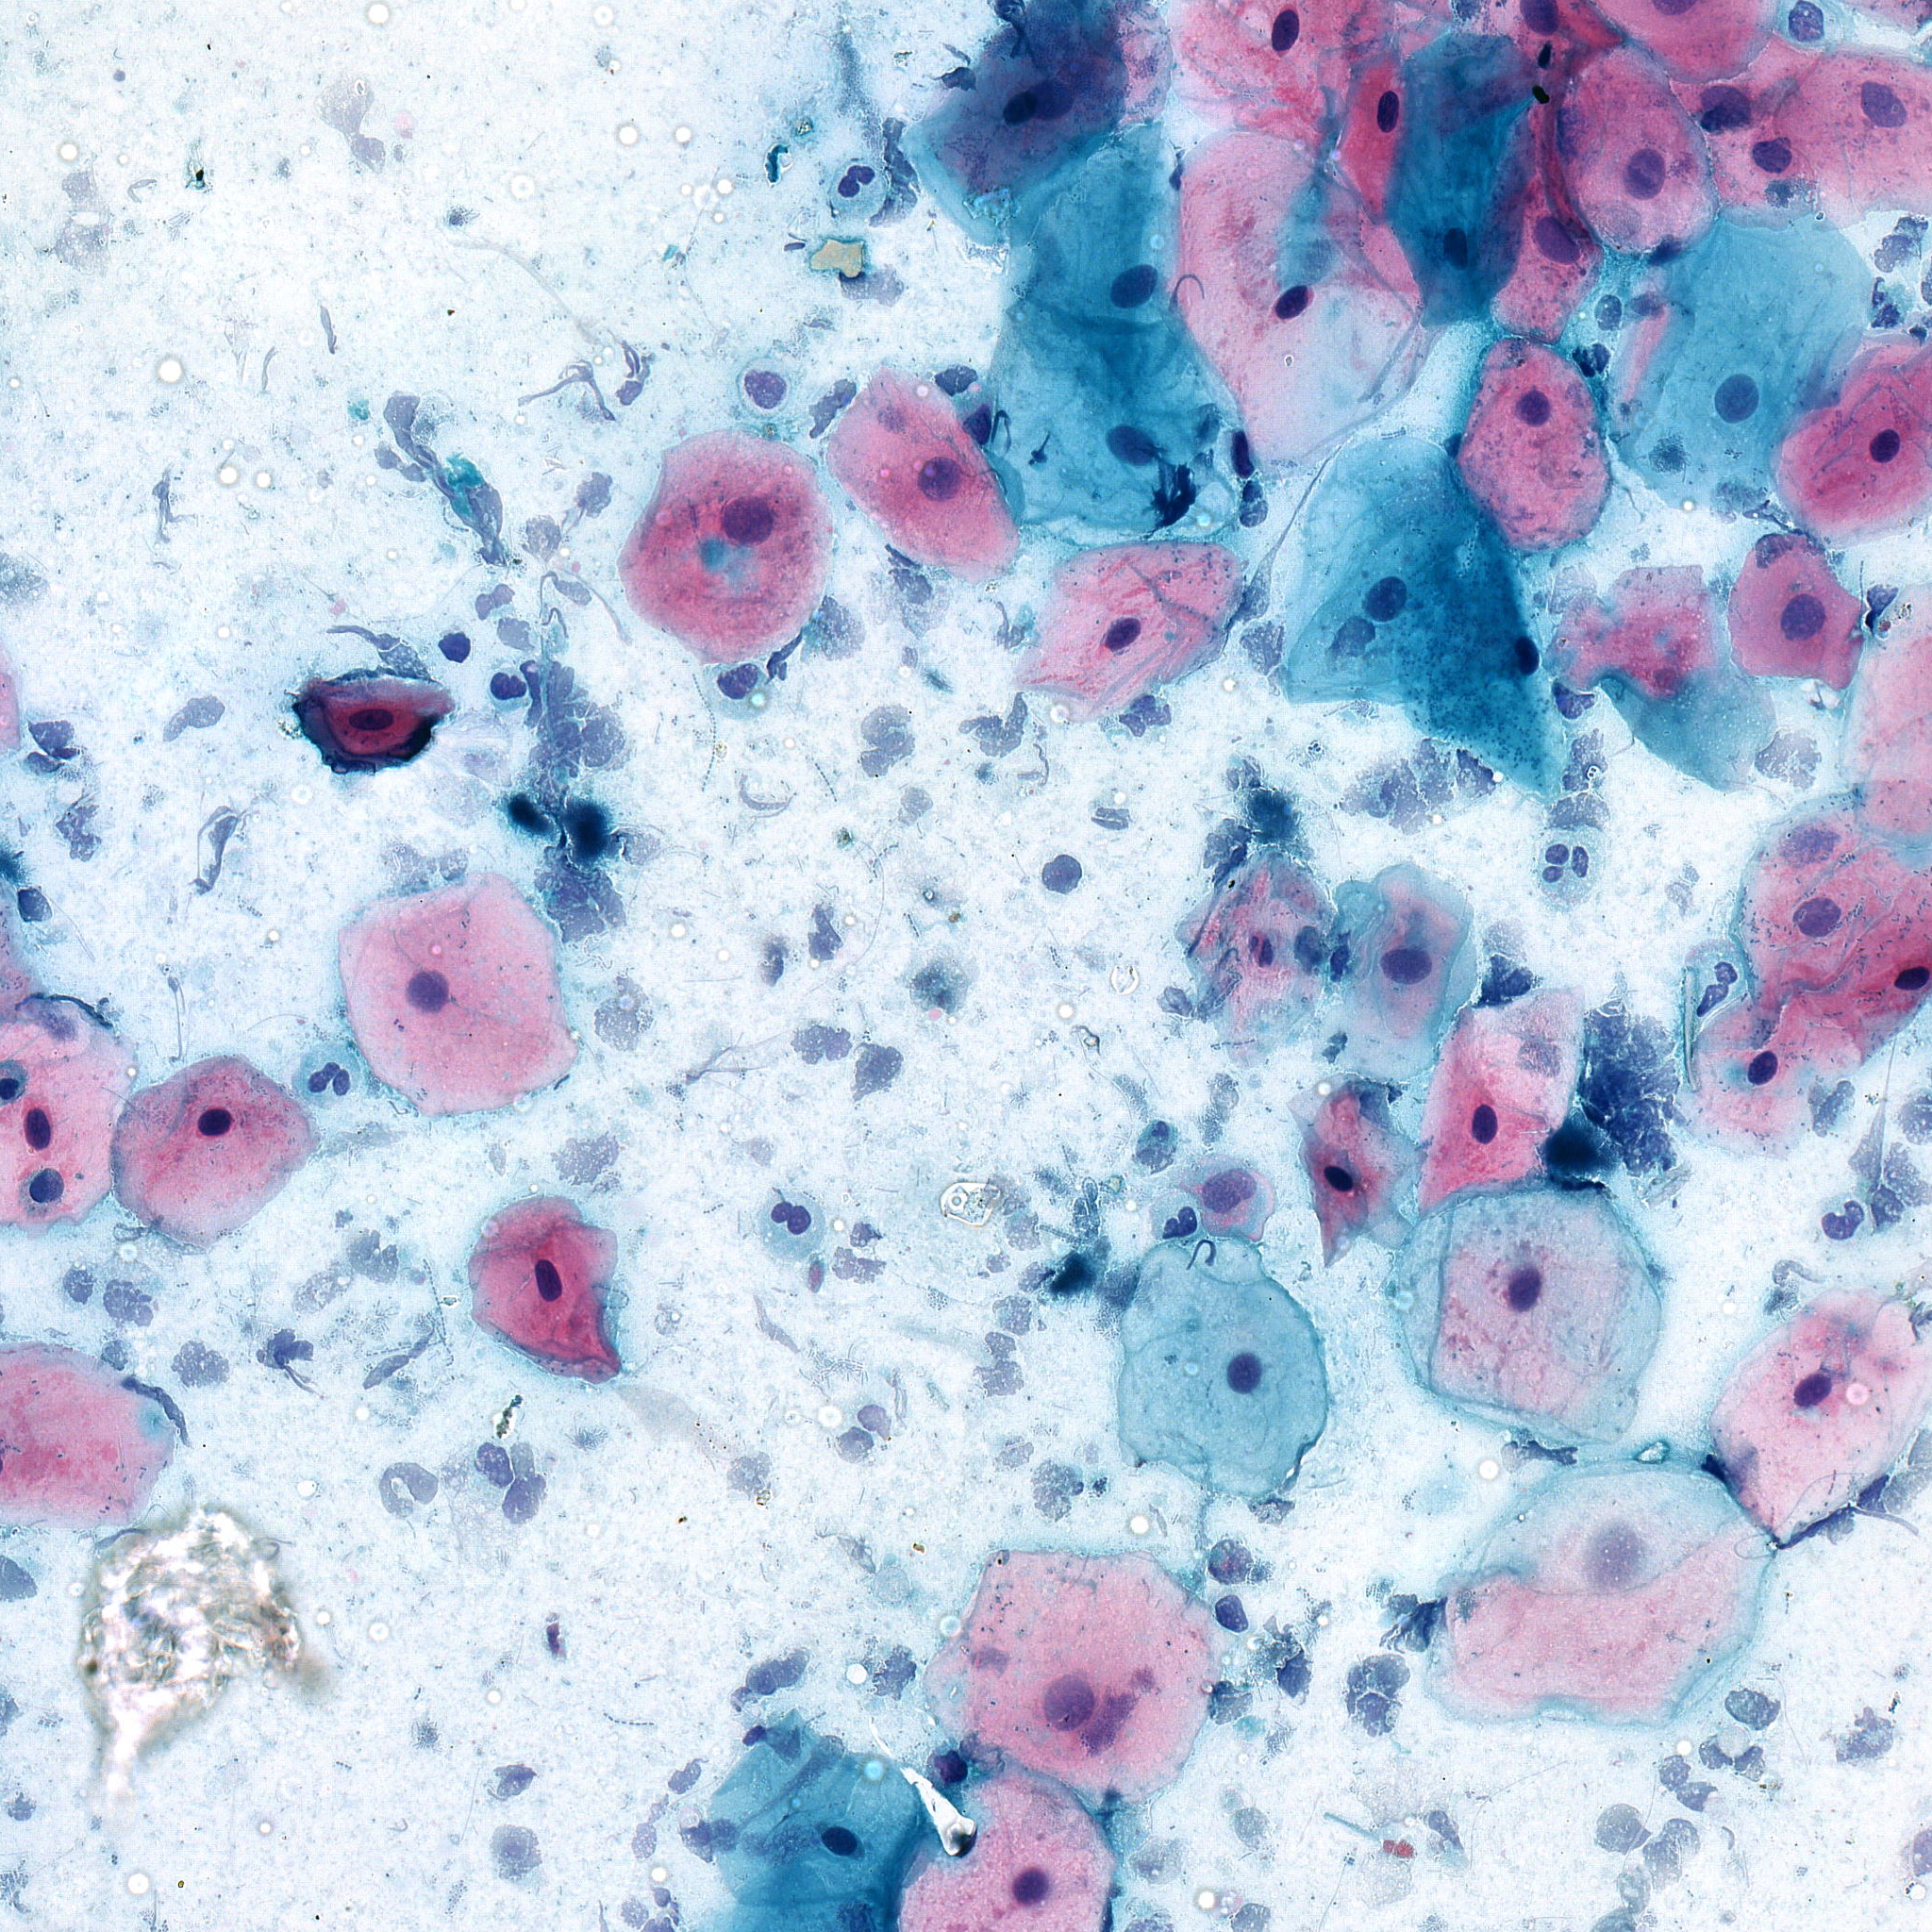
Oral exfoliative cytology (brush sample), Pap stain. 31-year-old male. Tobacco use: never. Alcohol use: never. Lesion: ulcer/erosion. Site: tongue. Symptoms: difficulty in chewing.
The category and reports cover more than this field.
Cytological category of the sample: II or III of IV, changes from mild to suspicious, short of a definite malignant diagnosis.
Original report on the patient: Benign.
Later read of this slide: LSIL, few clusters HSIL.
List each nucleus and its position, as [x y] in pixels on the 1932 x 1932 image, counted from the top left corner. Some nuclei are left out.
Nuclei: [1674 8]; [1466 11]; [1539 17]; [1806 21]; [1285 30]; [1051 99]; [1884 104]; [1727 107]; [1019 108]; [1387 111]; [1772 155]; [1644 173]; [1556 239]; [1455 248]; [1133 286]; [1295 303]; [1608 313]; [1736 398]; [1533 407]; [1133 445]; [1884 445]; [1667 453]; [940 478]; [747 520]; [1385 599]; [1803 616]; [1121 635]; [1352 636]; [371 719]; [1809 846]; [1816 917]; [1309 945]; [1406 966]; [1912 978]; [428 991]; [1762 1067]; [10 1089]; [215 1122]; [1485 1124]; [37 1129]; [1339 1178]; [46 1186]; [548 1280]; [1524 1288]; [1244 1373]; [1812 1389]; [1067 1702]; [840 1840]; [1030 1886]